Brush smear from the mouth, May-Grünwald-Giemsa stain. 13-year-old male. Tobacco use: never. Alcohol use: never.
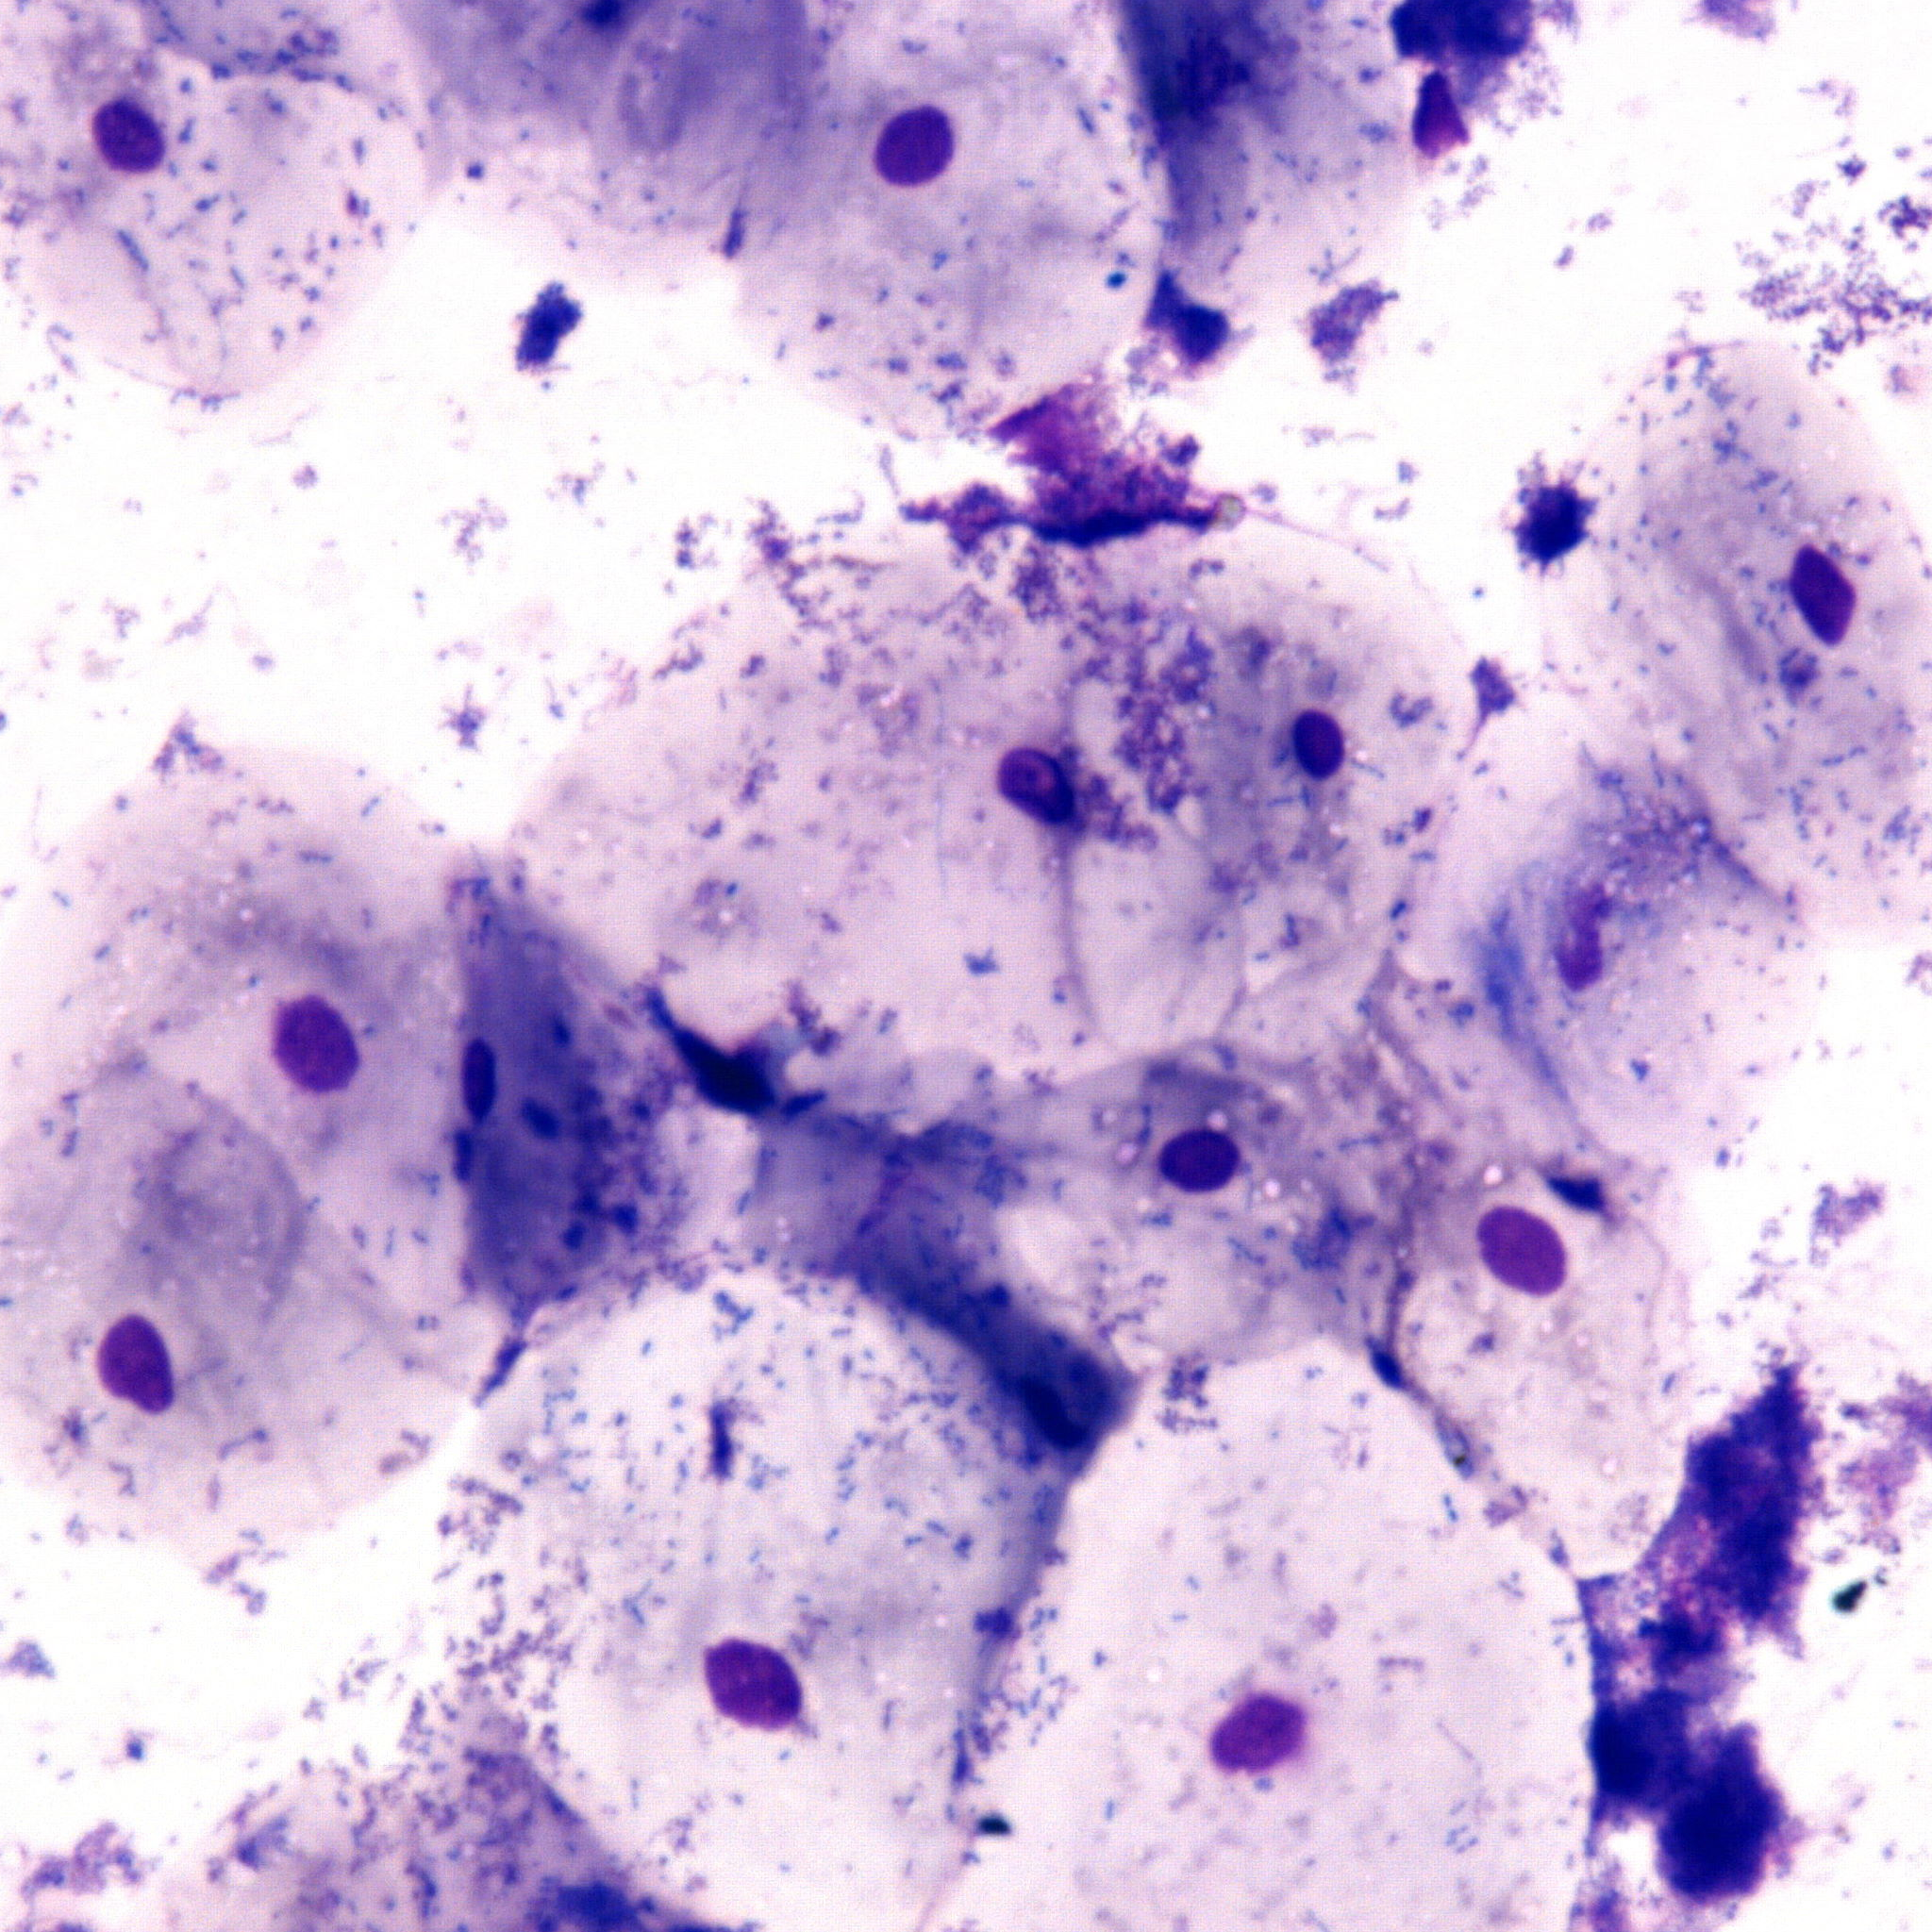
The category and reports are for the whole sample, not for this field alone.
The sample was graded category I on a scale from I to IV: normal or benign squamous epithelial cells, no cytological atypia.
Patient's initial cytology report: Normal.
Review of this slide: NILM.
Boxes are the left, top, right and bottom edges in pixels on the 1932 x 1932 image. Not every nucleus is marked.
Nuclei: left=92, top=97, right=165, bottom=173; left=874, top=106, right=954, bottom=186; left=1789, top=544, right=1856, bottom=644; left=1291, top=709, right=1344, bottom=778; left=997, top=746, right=1077, bottom=824; left=274, top=995, right=359, bottom=1092; left=1157, top=1125, right=1241, bottom=1191; left=1475, top=1205, right=1567, bottom=1296; left=96, top=1314, right=174, bottom=1412; left=704, top=1638, right=802, bottom=1729; left=1209, top=1692, right=1306, bottom=1773